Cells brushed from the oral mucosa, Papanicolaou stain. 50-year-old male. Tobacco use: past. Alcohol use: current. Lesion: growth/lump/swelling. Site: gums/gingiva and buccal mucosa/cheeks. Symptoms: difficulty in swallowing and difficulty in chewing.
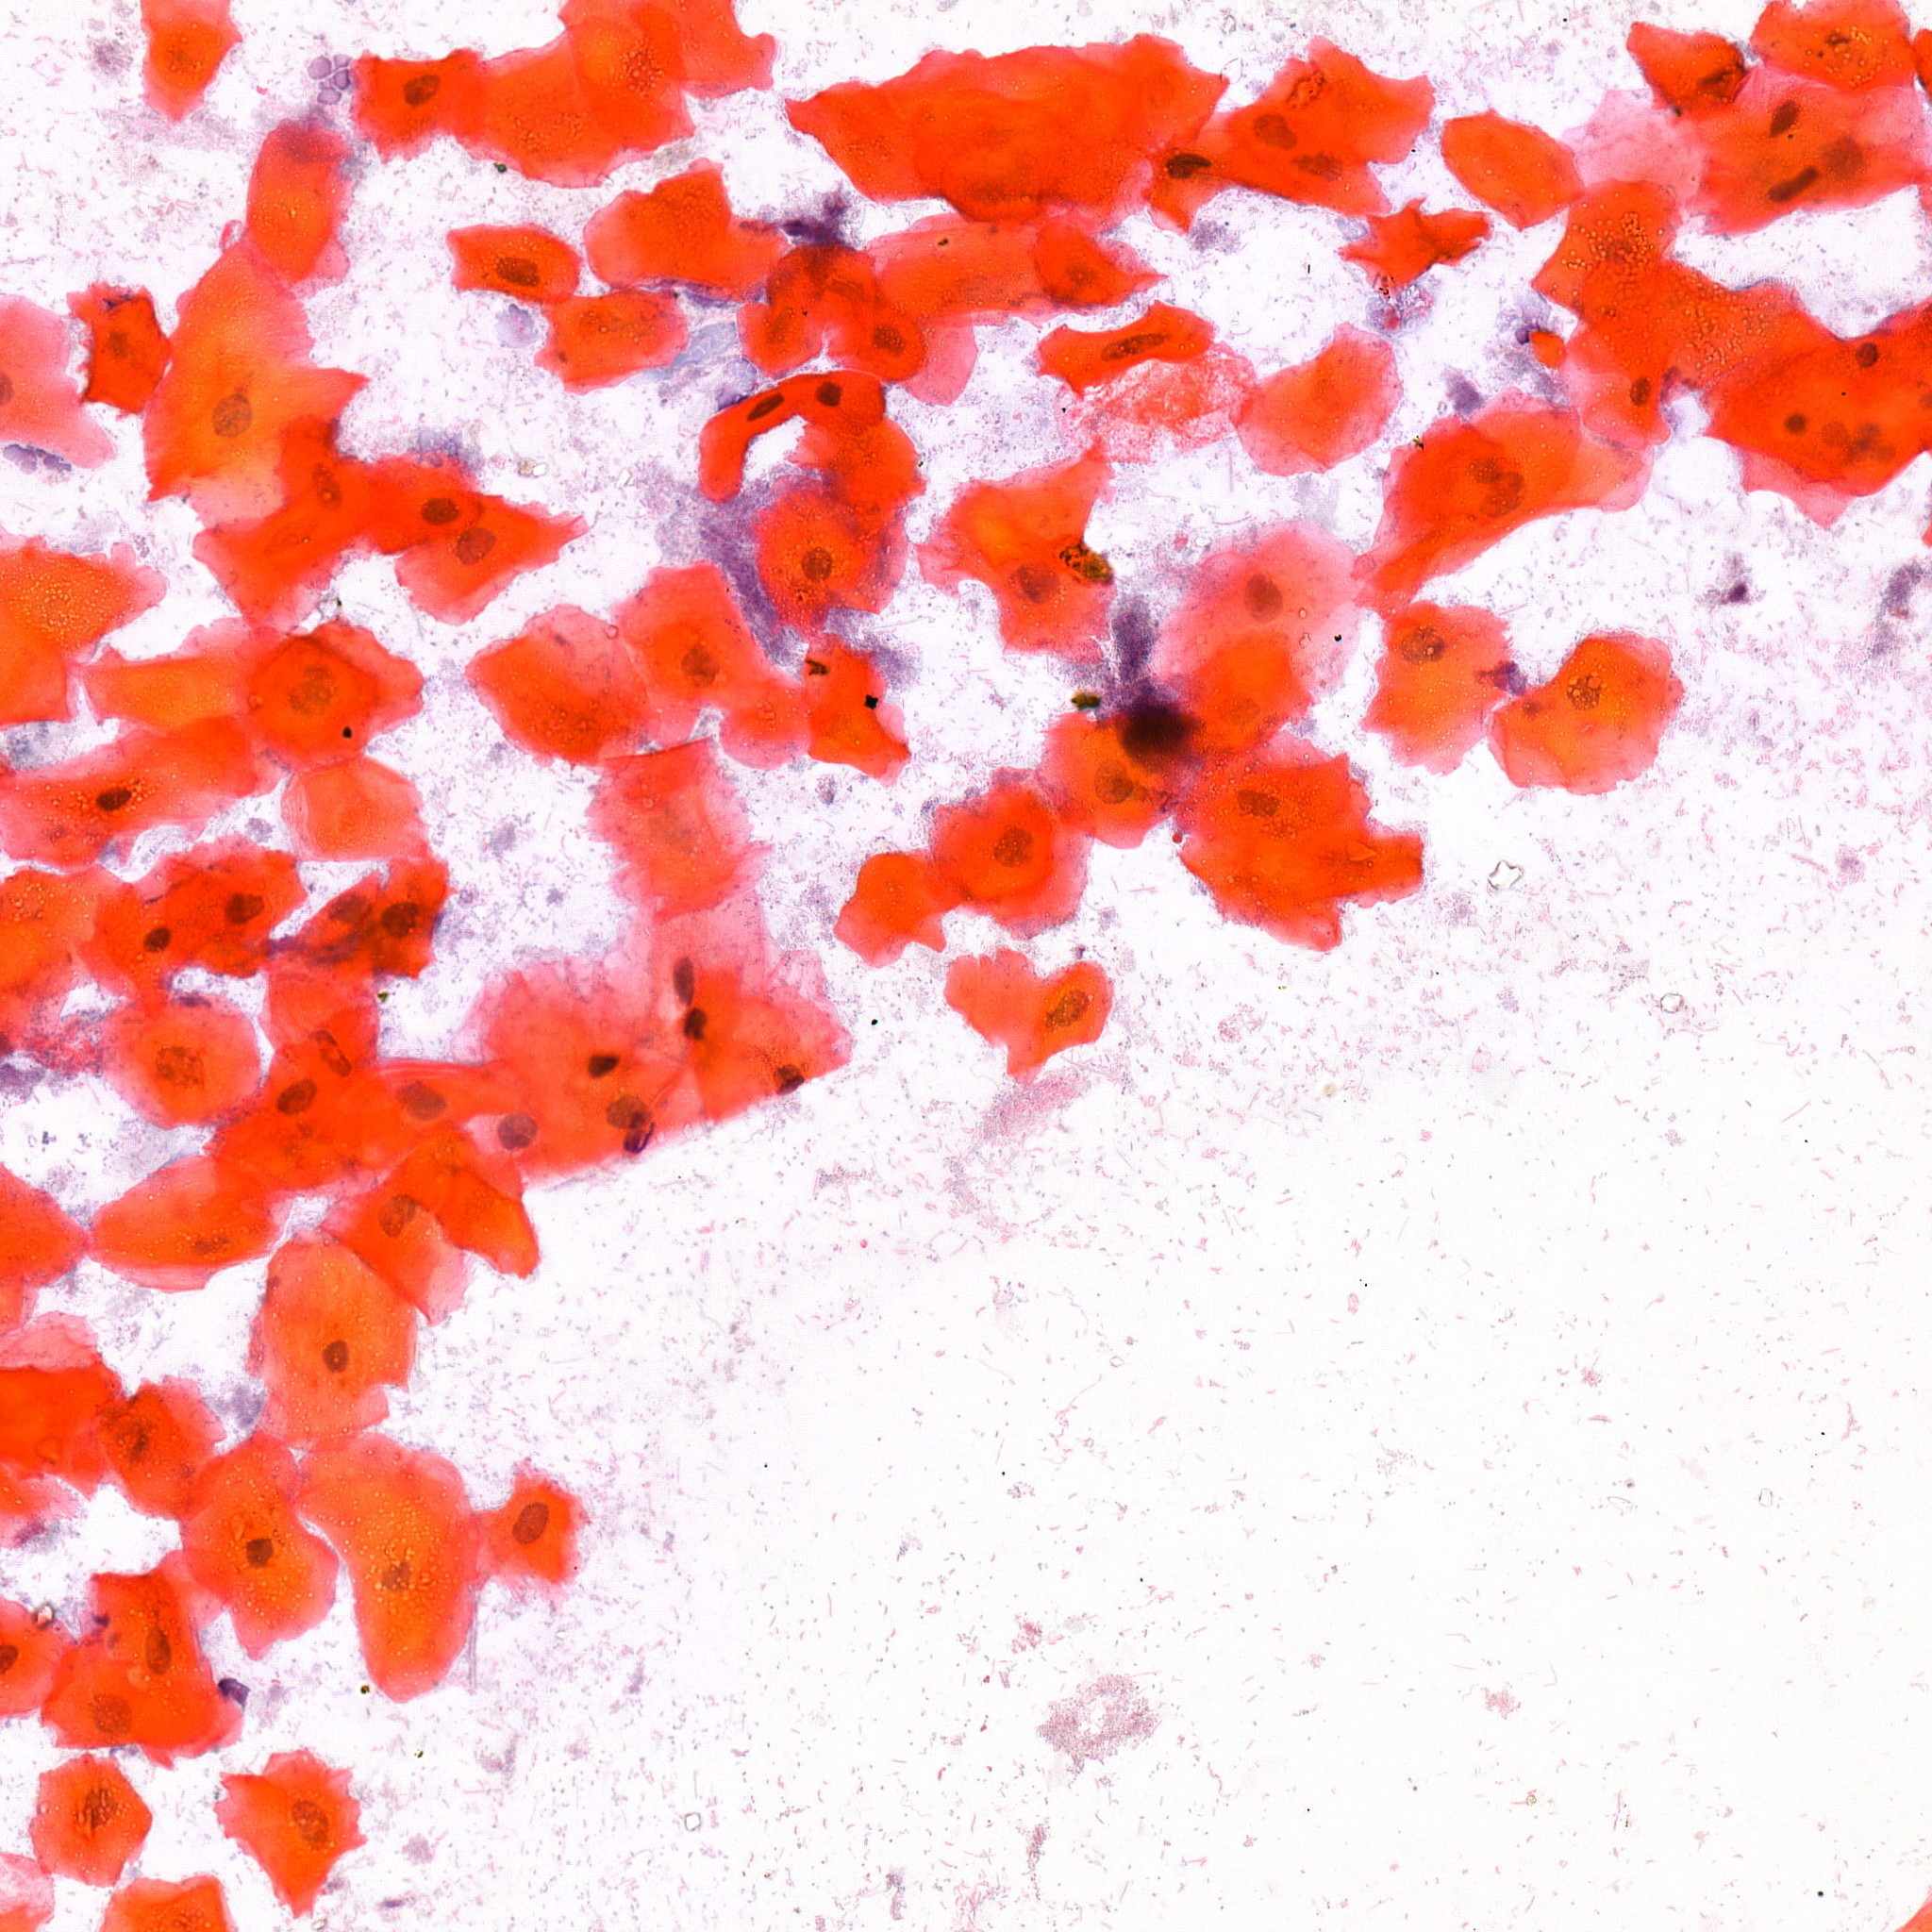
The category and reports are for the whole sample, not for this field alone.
The sample was graded category I on a scale from I to IV: benign squamous cells without atypia.
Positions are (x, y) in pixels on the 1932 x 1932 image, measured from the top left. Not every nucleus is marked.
Nuclei: (641, 67); (421, 90); (1784, 119); (1274, 132); (1845, 157); (1319, 168); (518, 273); (888, 340); (118, 344); (1640, 391); (829, 394); (766, 407); (232, 416); (1794, 424); (1836, 435); (1482, 470); (327, 484); (1504, 494); (439, 512); (476, 547); (817, 566); (1033, 583); (1264, 598); (1422, 645); (699, 666); (1584, 694); (309, 697); (1240, 710); (1114, 782); (114, 799); (1258, 803); (1014, 848); (245, 908); (401, 919); (155, 941); (684, 981); (1067, 1011); (334, 1053); (297, 1097); (421, 1099); (629, 1113); (519, 1132); (398, 1216); (213, 1245); (335, 1356); (531, 1524); (259, 1552); (397, 1575); (158, 1649); (9, 1659); (112, 1713); (102, 1808); (312, 1824)
First report, for the patient: Focal dense lymphocytic infiltrate with fibrosis.
Second report, for this slide: Normal, uneven smear.